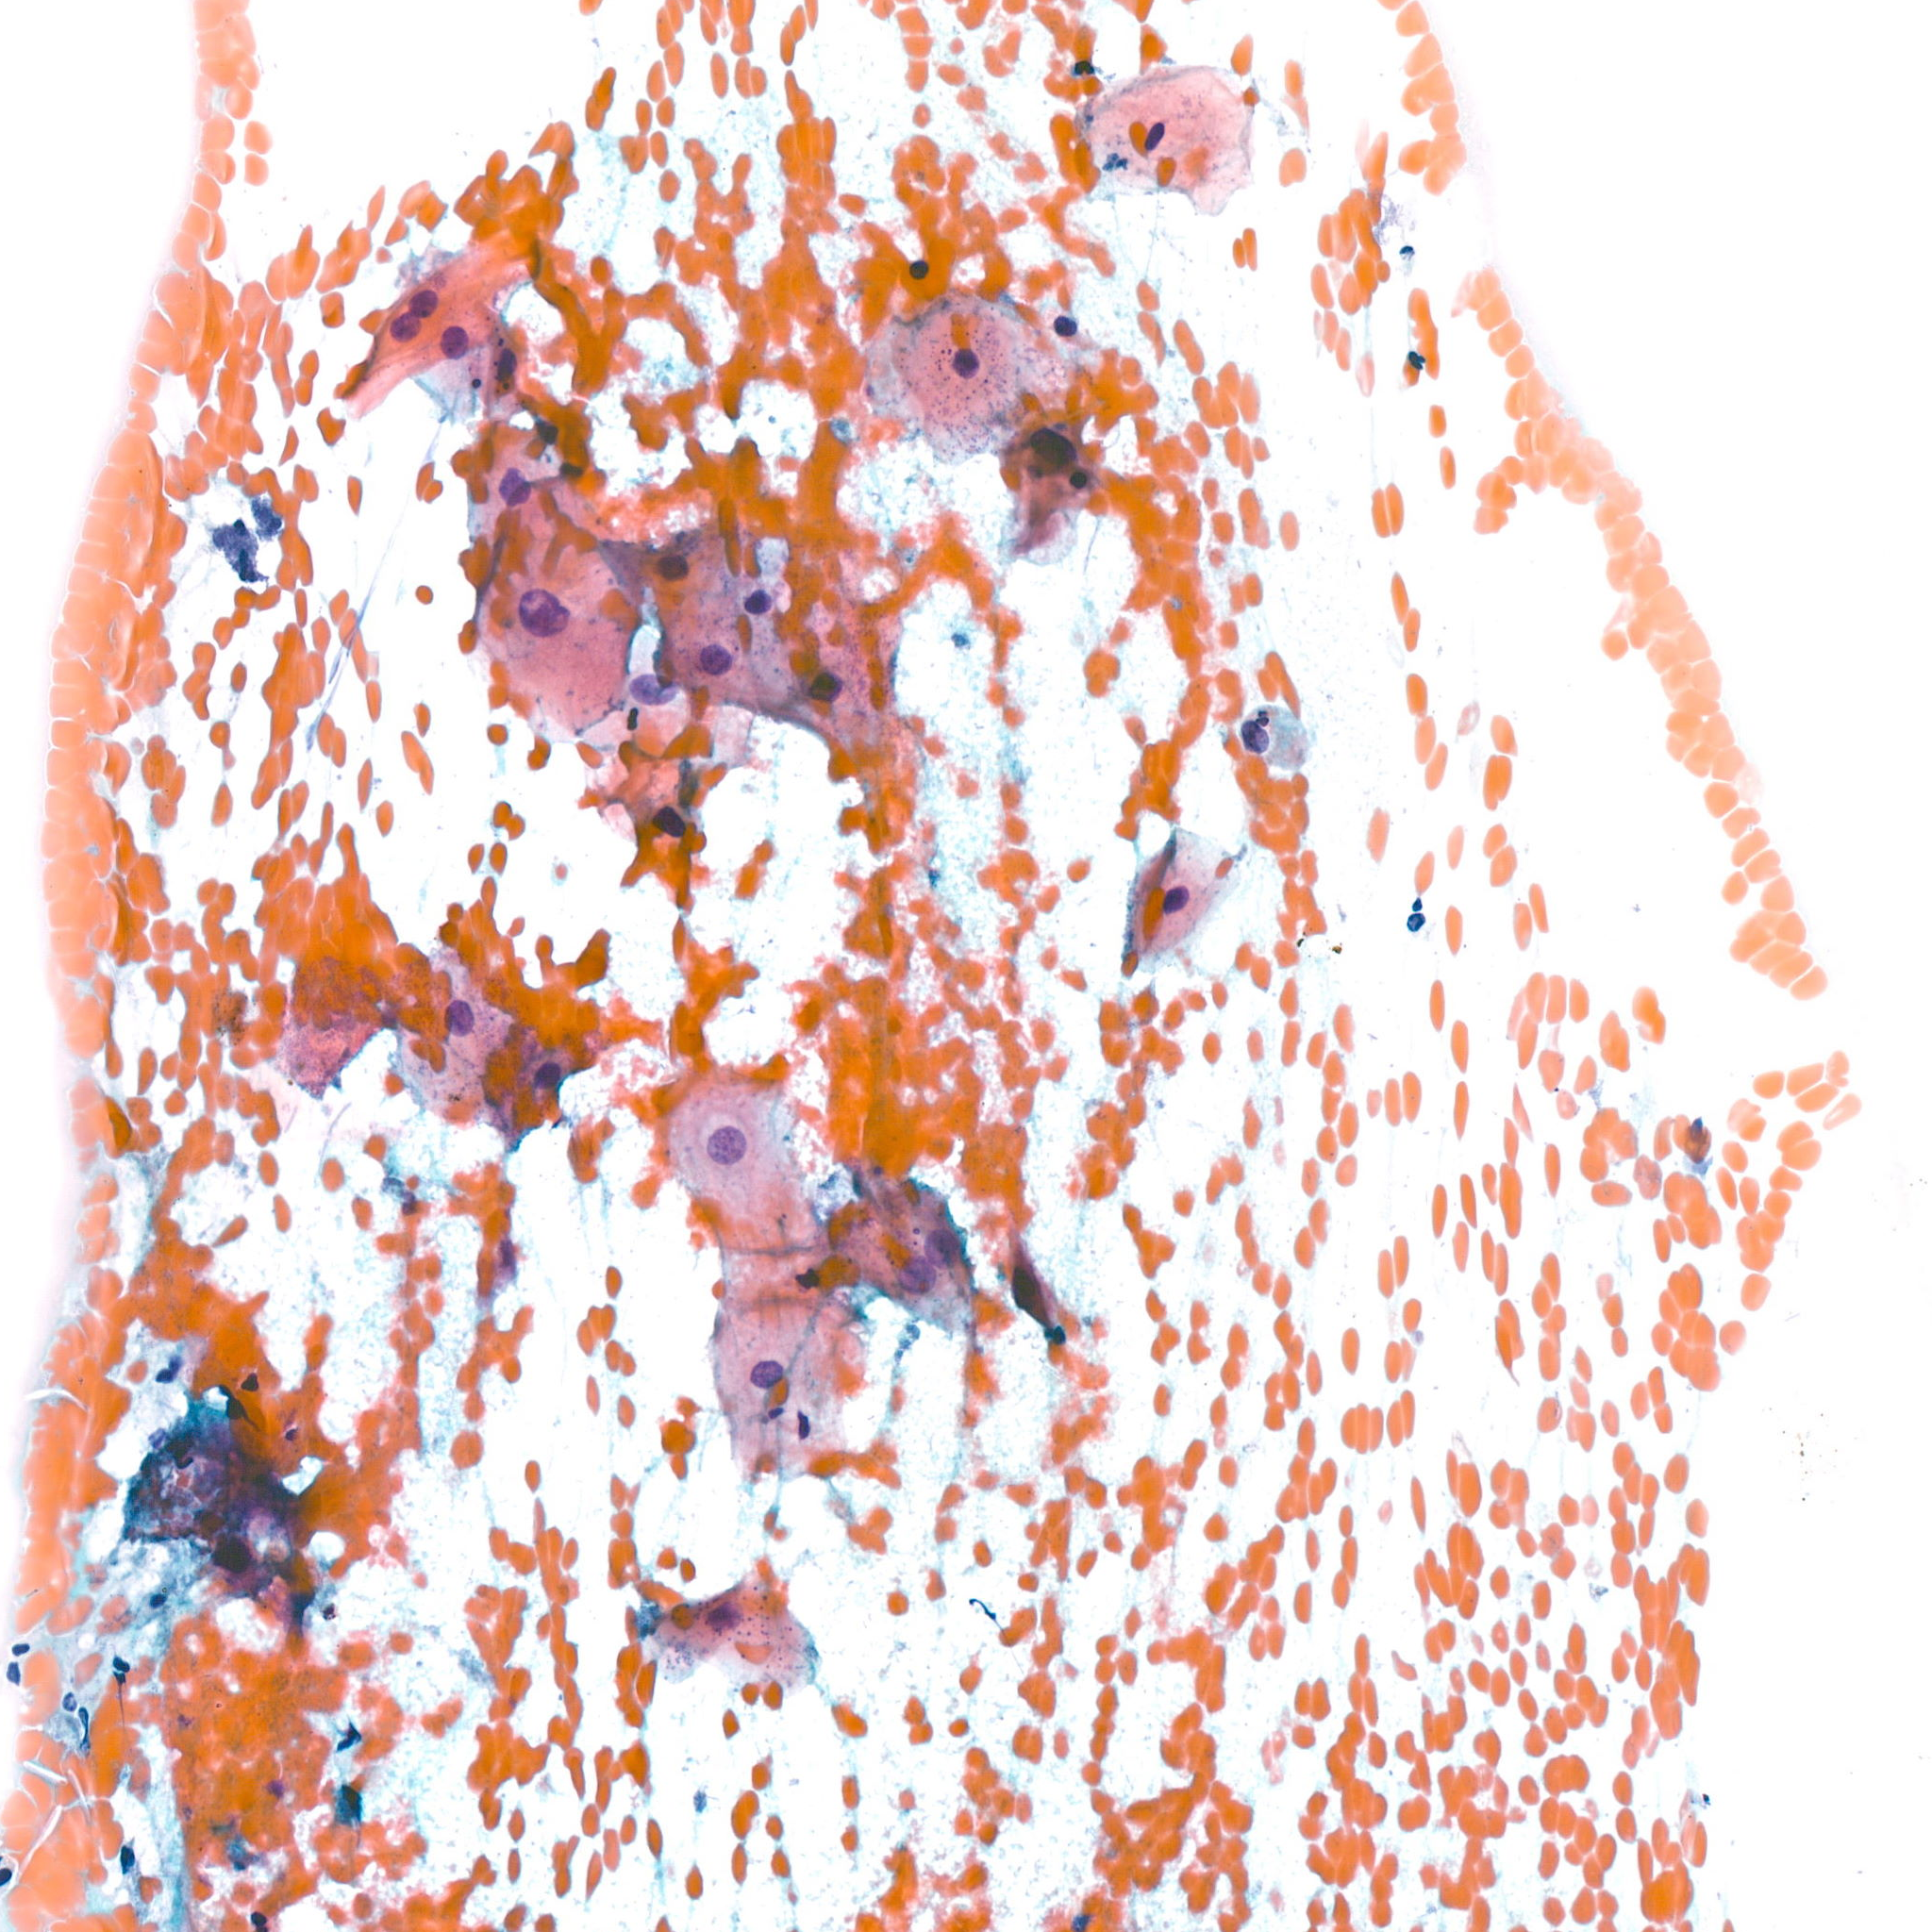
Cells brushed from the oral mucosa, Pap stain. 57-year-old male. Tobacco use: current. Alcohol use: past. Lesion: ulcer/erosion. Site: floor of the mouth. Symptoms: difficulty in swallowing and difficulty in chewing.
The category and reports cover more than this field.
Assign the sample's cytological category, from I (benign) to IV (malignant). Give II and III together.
Category II or III: changes from mild to suspicious, short of a definite malignant diagnosis.
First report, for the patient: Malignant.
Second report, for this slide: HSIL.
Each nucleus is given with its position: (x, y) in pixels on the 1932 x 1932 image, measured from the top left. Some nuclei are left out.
Nuclei: (1155, 136); (424, 303); (1065, 326); (405, 329); (454, 341); (966, 364); (506, 366); (1055, 447); (515, 487); (672, 567); (758, 601); (544, 613); (716, 659); (824, 687); (651, 691); (1255, 736); (669, 822); (1175, 900); (459, 1017); (549, 1075); (726, 1145); (917, 1276); (767, 1374); (234, 1554); (724, 1618)